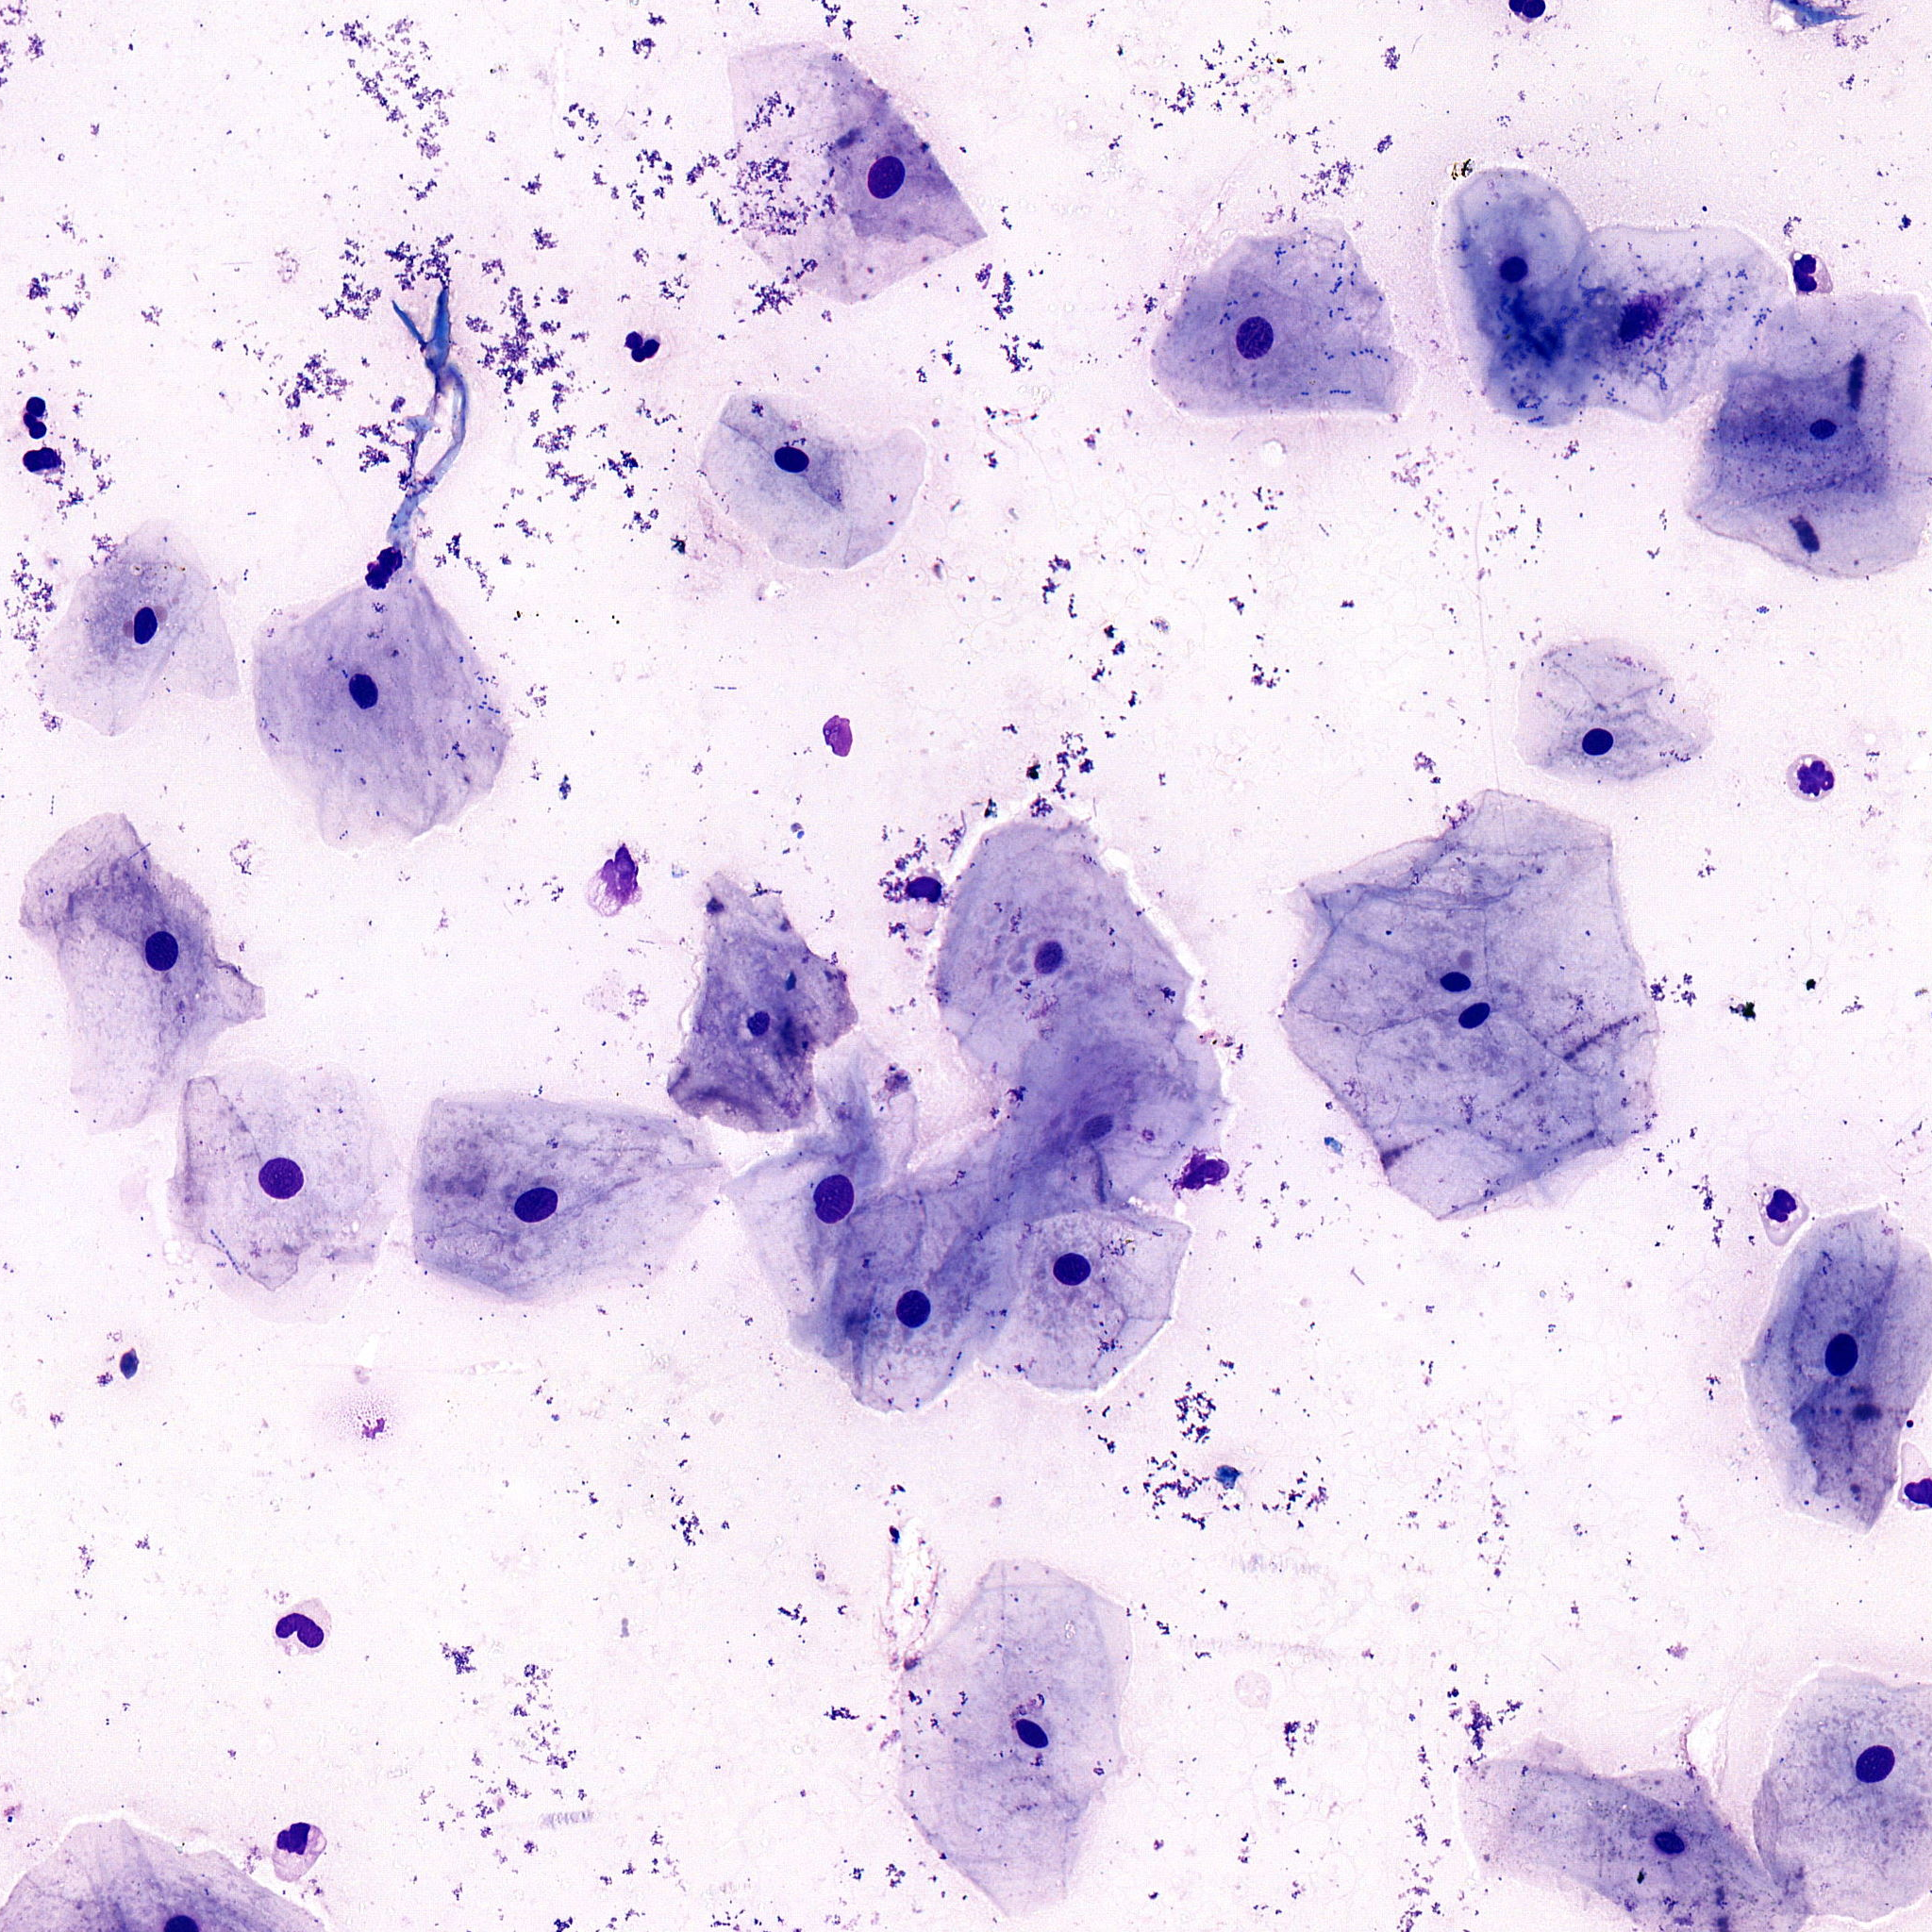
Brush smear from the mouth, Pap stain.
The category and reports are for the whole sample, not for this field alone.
Sample category I (scale I to IV): normal or benign squamous epithelial cells, no cytological atypia.
First report, for the patient: Normal.
Second report, for this slide: NILM.
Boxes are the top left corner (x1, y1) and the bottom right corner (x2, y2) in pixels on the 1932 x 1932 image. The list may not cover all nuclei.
Nuclei: x1=868, y1=155, x2=905, y2=199; x1=1499, y1=256, x2=1527, y2=282; x1=1619, y1=303, x2=1657, y2=342; x1=1237, y1=317, x2=1272, y2=358; x1=1809, y1=420, x2=1836, y2=440; x1=774, y1=446, x2=808, y2=473; x1=134, y1=606, x2=158, y2=644; x1=349, y1=675, x2=377, y2=708; x1=1582, y1=727, x2=1612, y2=757; x1=146, y1=931, x2=177, y2=971; x1=1035, y1=941, x2=1062, y2=973; x1=1440, y1=972, x2=1472, y2=991; x1=1459, y1=1003, x2=1490, y2=1028; x1=747, y1=1012, x2=770, y2=1035; x1=1082, y1=1115, x2=1112, y2=1142; x1=259, y1=1157, x2=303, y2=1199; x1=812, y1=1174, x2=854, y2=1224; x1=513, y1=1188, x2=558, y2=1224; x1=1054, y1=1253, x2=1091, y2=1284; x1=895, y1=1289, x2=930, y2=1327; x1=1825, y1=1333, x2=1857, y2=1376; x1=1016, y1=1719, x2=1048, y2=1747; x1=1856, y1=1746, x2=1894, y2=1783; x1=1656, y1=1832, x2=1685, y2=1855; x1=165, y1=1916, x2=199, y2=1932